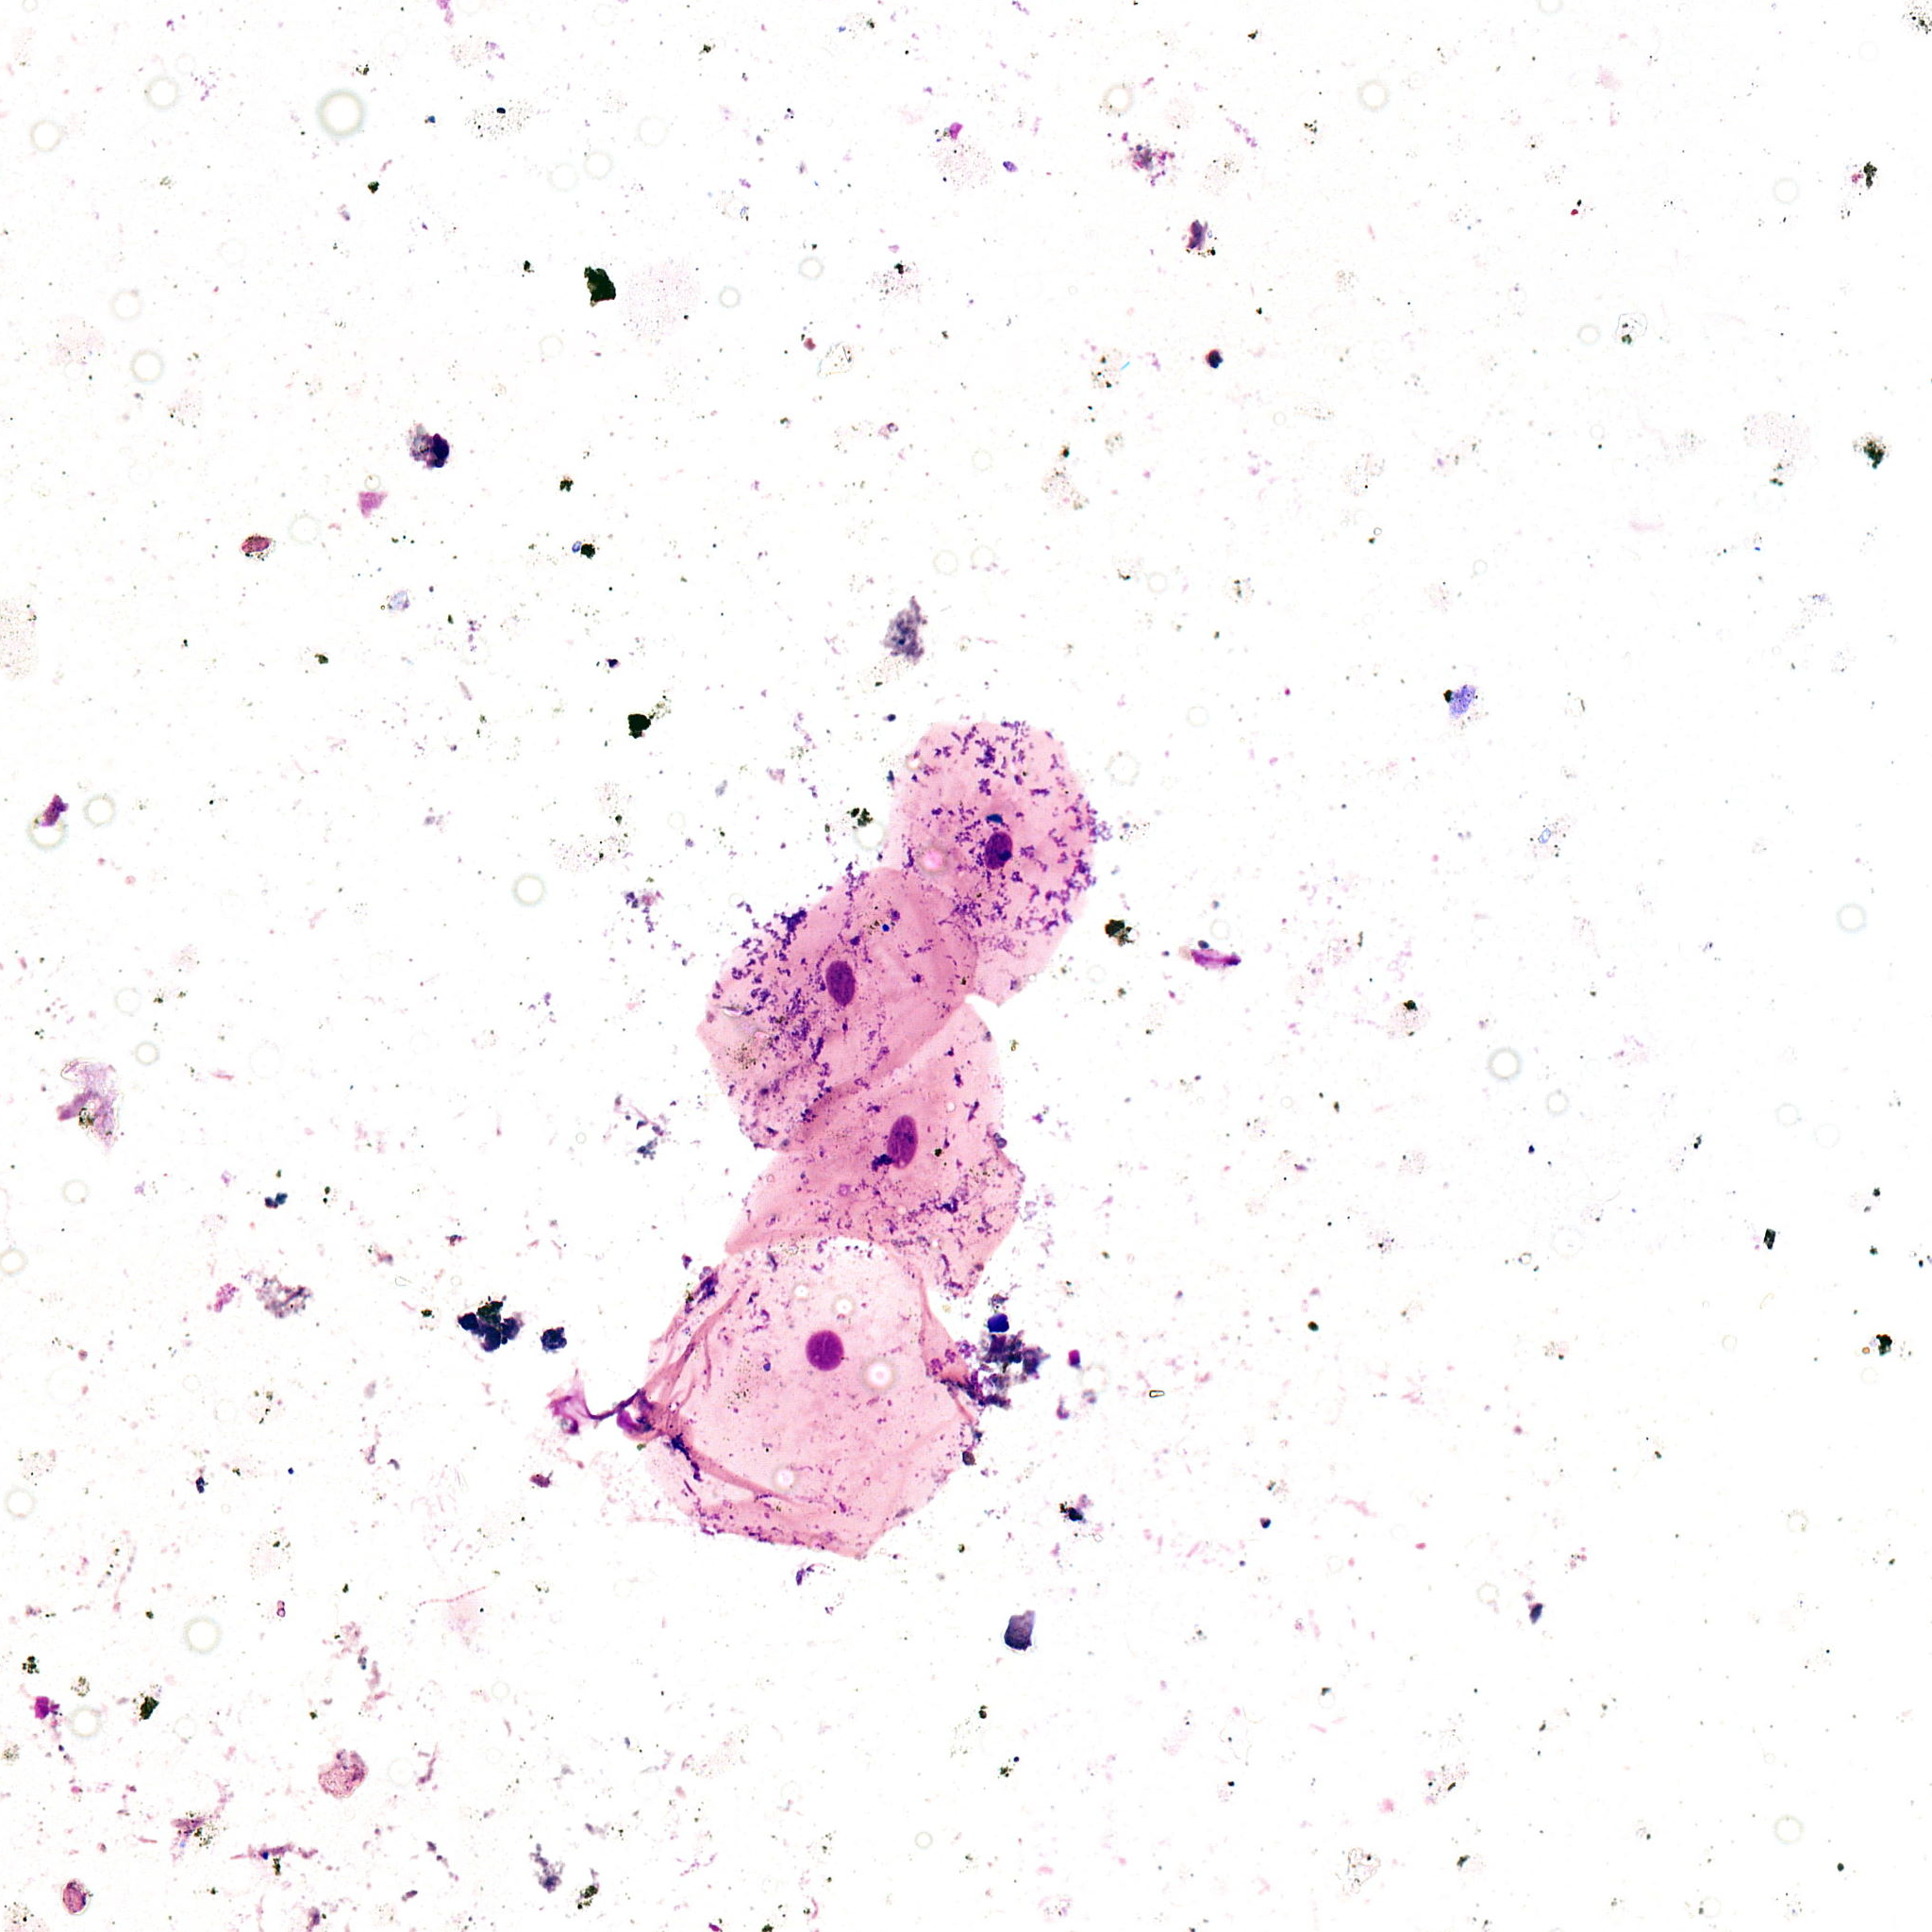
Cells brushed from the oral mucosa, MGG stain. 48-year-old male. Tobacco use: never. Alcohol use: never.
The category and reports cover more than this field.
Cytological category of the sample: I of IV, benign squamous cells without atypia.
Patient's initial cytology report: Normal.
Review of this slide: NILM.
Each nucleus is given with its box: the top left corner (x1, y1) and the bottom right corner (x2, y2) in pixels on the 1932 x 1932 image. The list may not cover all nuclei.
Nuclei: x1=984, y1=831, x2=1014, y2=870; x1=826, y1=960, x2=857, y2=1006; x1=886, y1=1116, x2=916, y2=1169; x1=806, y1=1330, x2=843, y2=1370